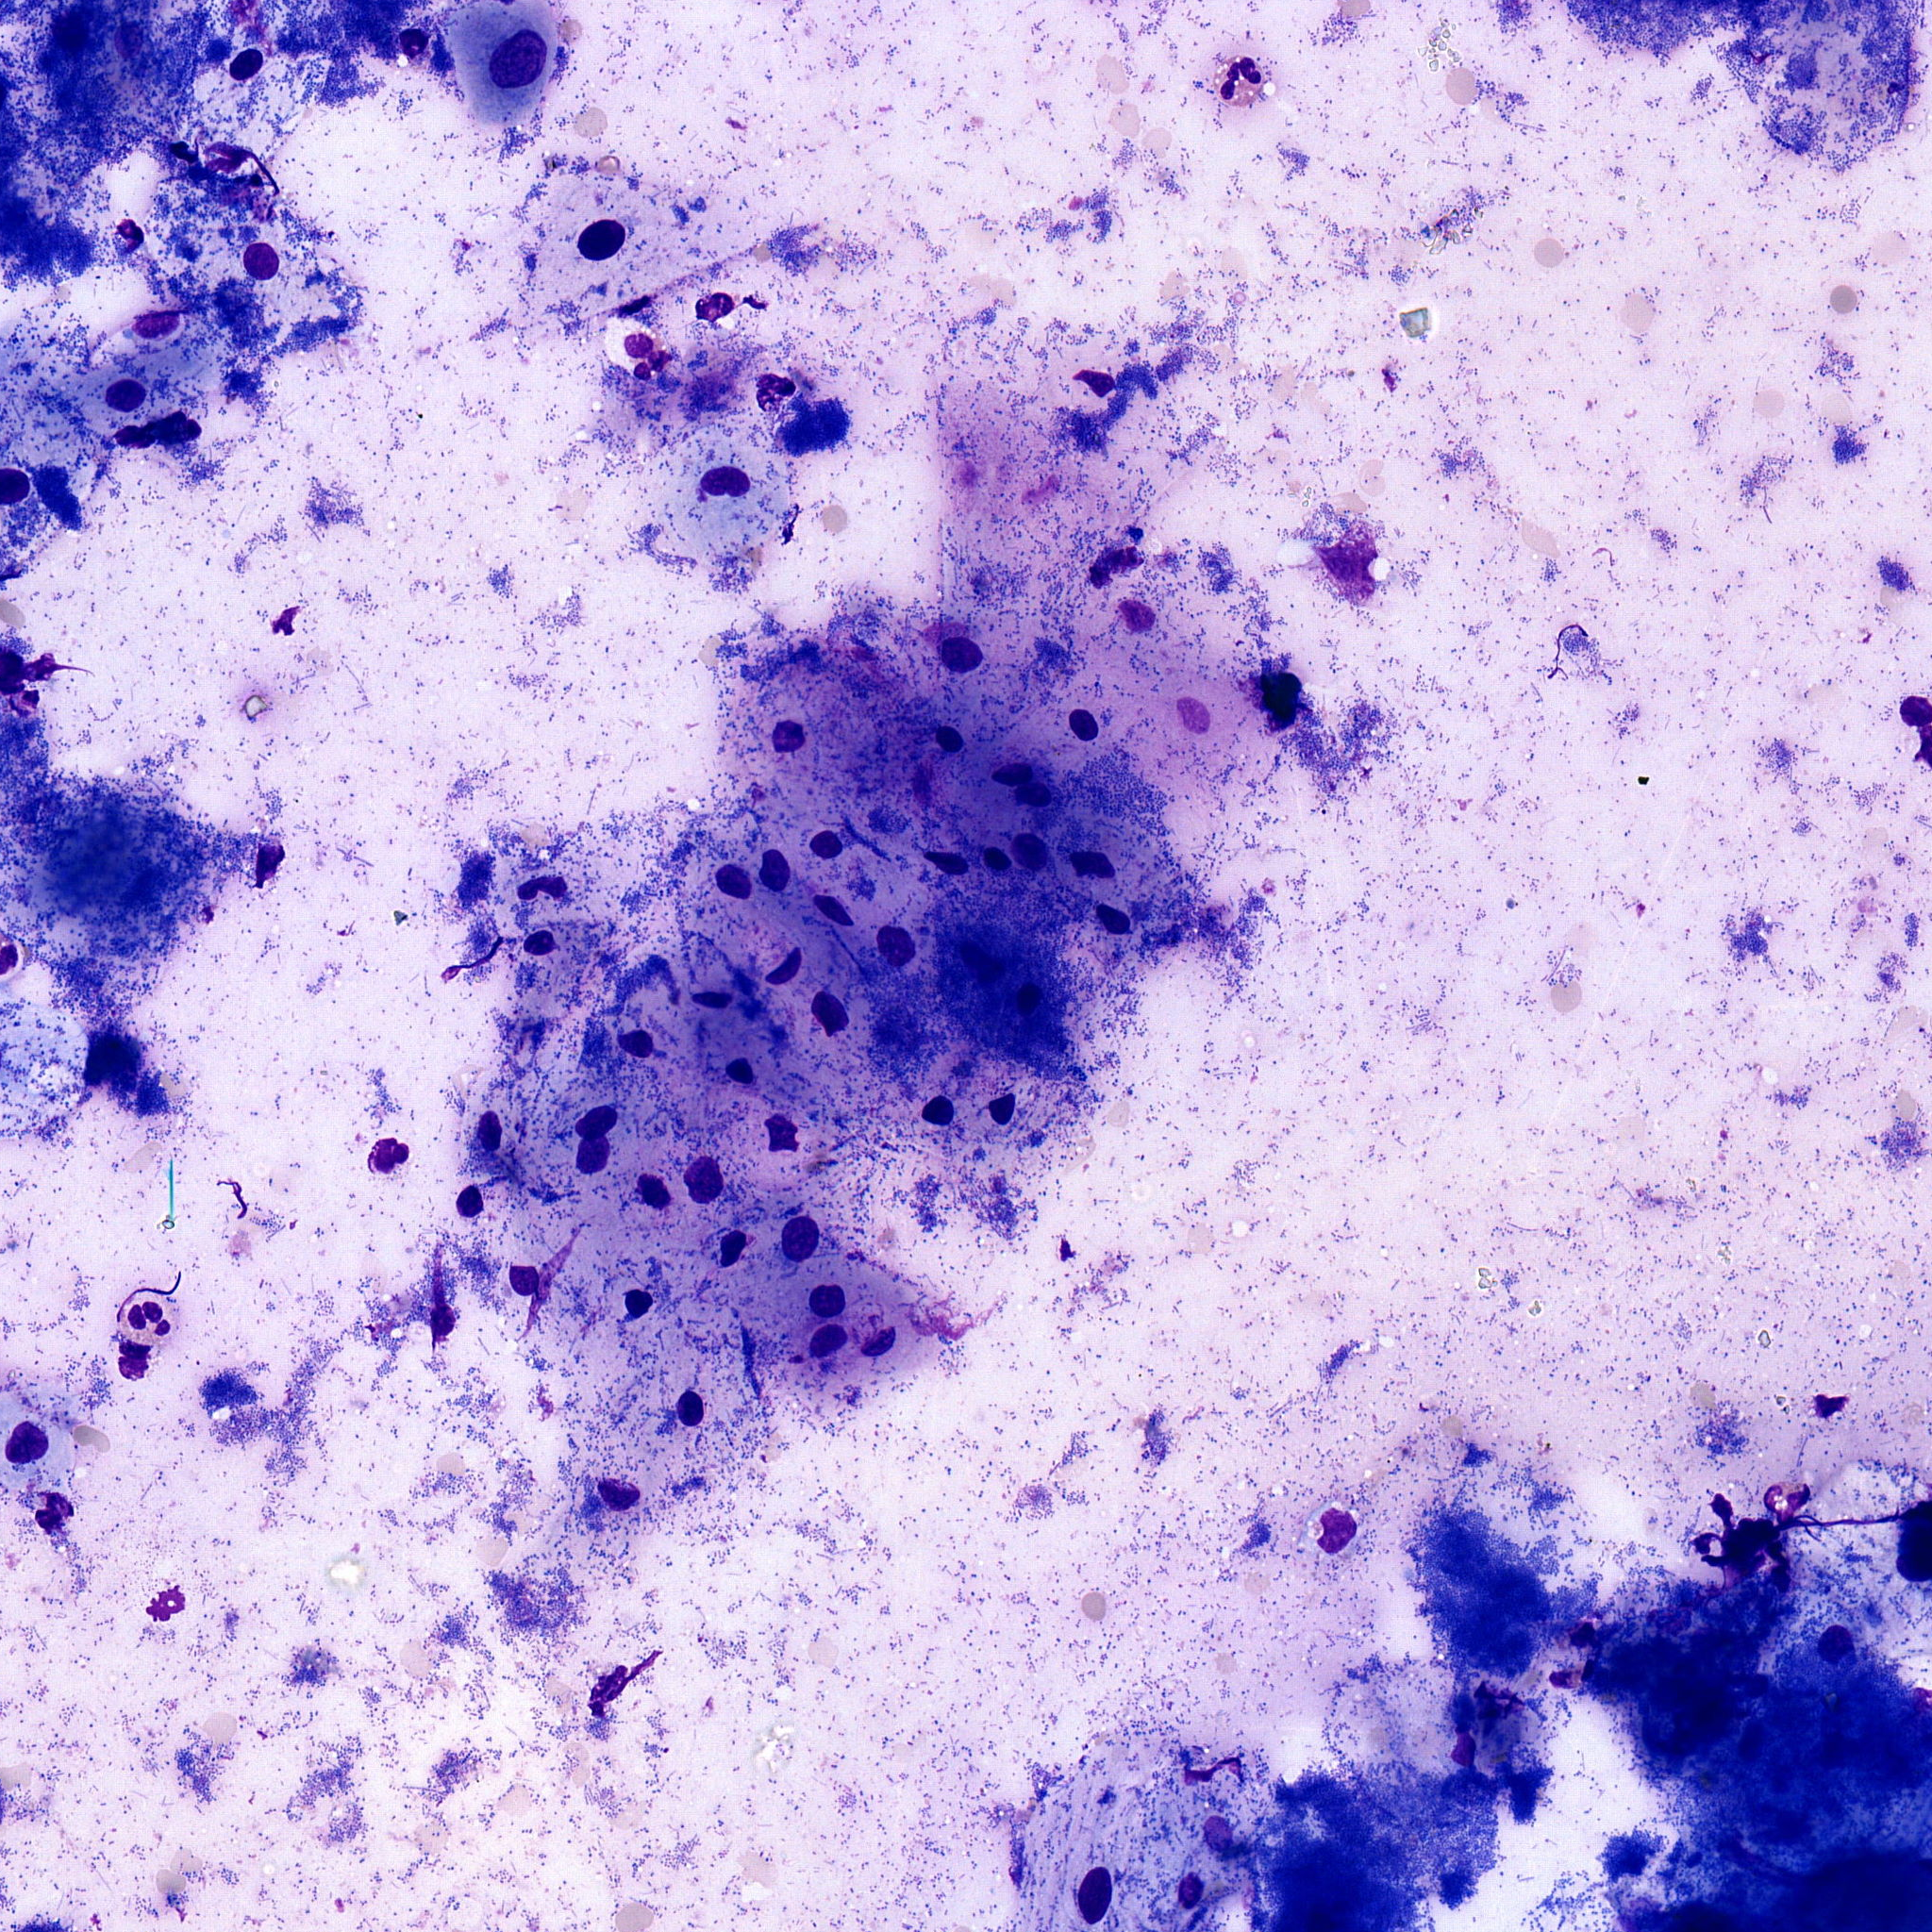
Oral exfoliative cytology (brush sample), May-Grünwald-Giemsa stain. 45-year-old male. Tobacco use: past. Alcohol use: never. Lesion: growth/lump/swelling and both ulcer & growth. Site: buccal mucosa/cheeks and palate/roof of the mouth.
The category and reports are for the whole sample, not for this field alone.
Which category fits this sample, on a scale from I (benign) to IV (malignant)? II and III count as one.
Category II or III: mild changes up to atypical or suspicious cells, not definitely malignant.
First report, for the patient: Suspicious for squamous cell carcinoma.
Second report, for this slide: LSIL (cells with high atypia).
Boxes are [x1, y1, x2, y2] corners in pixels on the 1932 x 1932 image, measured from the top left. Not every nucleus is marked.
Nuclei: [114, 24, 142, 58]; [401, 28, 427, 58]; [491, 31, 545, 88]; [229, 49, 262, 79]; [577, 219, 625, 260]; [243, 242, 278, 279]; [105, 379, 145, 411]; [701, 466, 750, 496]; [0, 468, 30, 504]; [1118, 599, 1156, 631]; [941, 637, 982, 672]; [0, 646, 25, 693]; [1176, 697, 1209, 733]; [1069, 708, 1098, 741]; [771, 719, 805, 752]; [935, 725, 963, 752]; [991, 763, 1032, 786]; [1016, 785, 1052, 806]; [809, 830, 842, 858]; [1010, 833, 1048, 871]; [983, 847, 1010, 871]; [758, 849, 790, 891]; [715, 863, 751, 898]; [1096, 906, 1130, 933]; [524, 932, 554, 955]; [876, 924, 915, 966]; [1018, 982, 1041, 1016]; [810, 991, 848, 1036]; [617, 1029, 653, 1058]; [724, 1058, 753, 1083]; [922, 1095, 953, 1124]; [575, 1106, 617, 1140]; [476, 1110, 501, 1151]; [683, 1156, 723, 1203]; [635, 1174, 671, 1209]; [781, 1216, 818, 1261]; [719, 1229, 746, 1266]; [508, 1265, 539, 1295]; [808, 1285, 845, 1317]; [809, 1324, 846, 1357]; [860, 1326, 895, 1356]; [675, 1390, 703, 1425]; [6, 1424, 49, 1461]; [1818, 1624, 1852, 1663]; [1205, 1816, 1231, 1851]; [1180, 1875, 1202, 1907]; [1077, 1867, 1111, 1924]